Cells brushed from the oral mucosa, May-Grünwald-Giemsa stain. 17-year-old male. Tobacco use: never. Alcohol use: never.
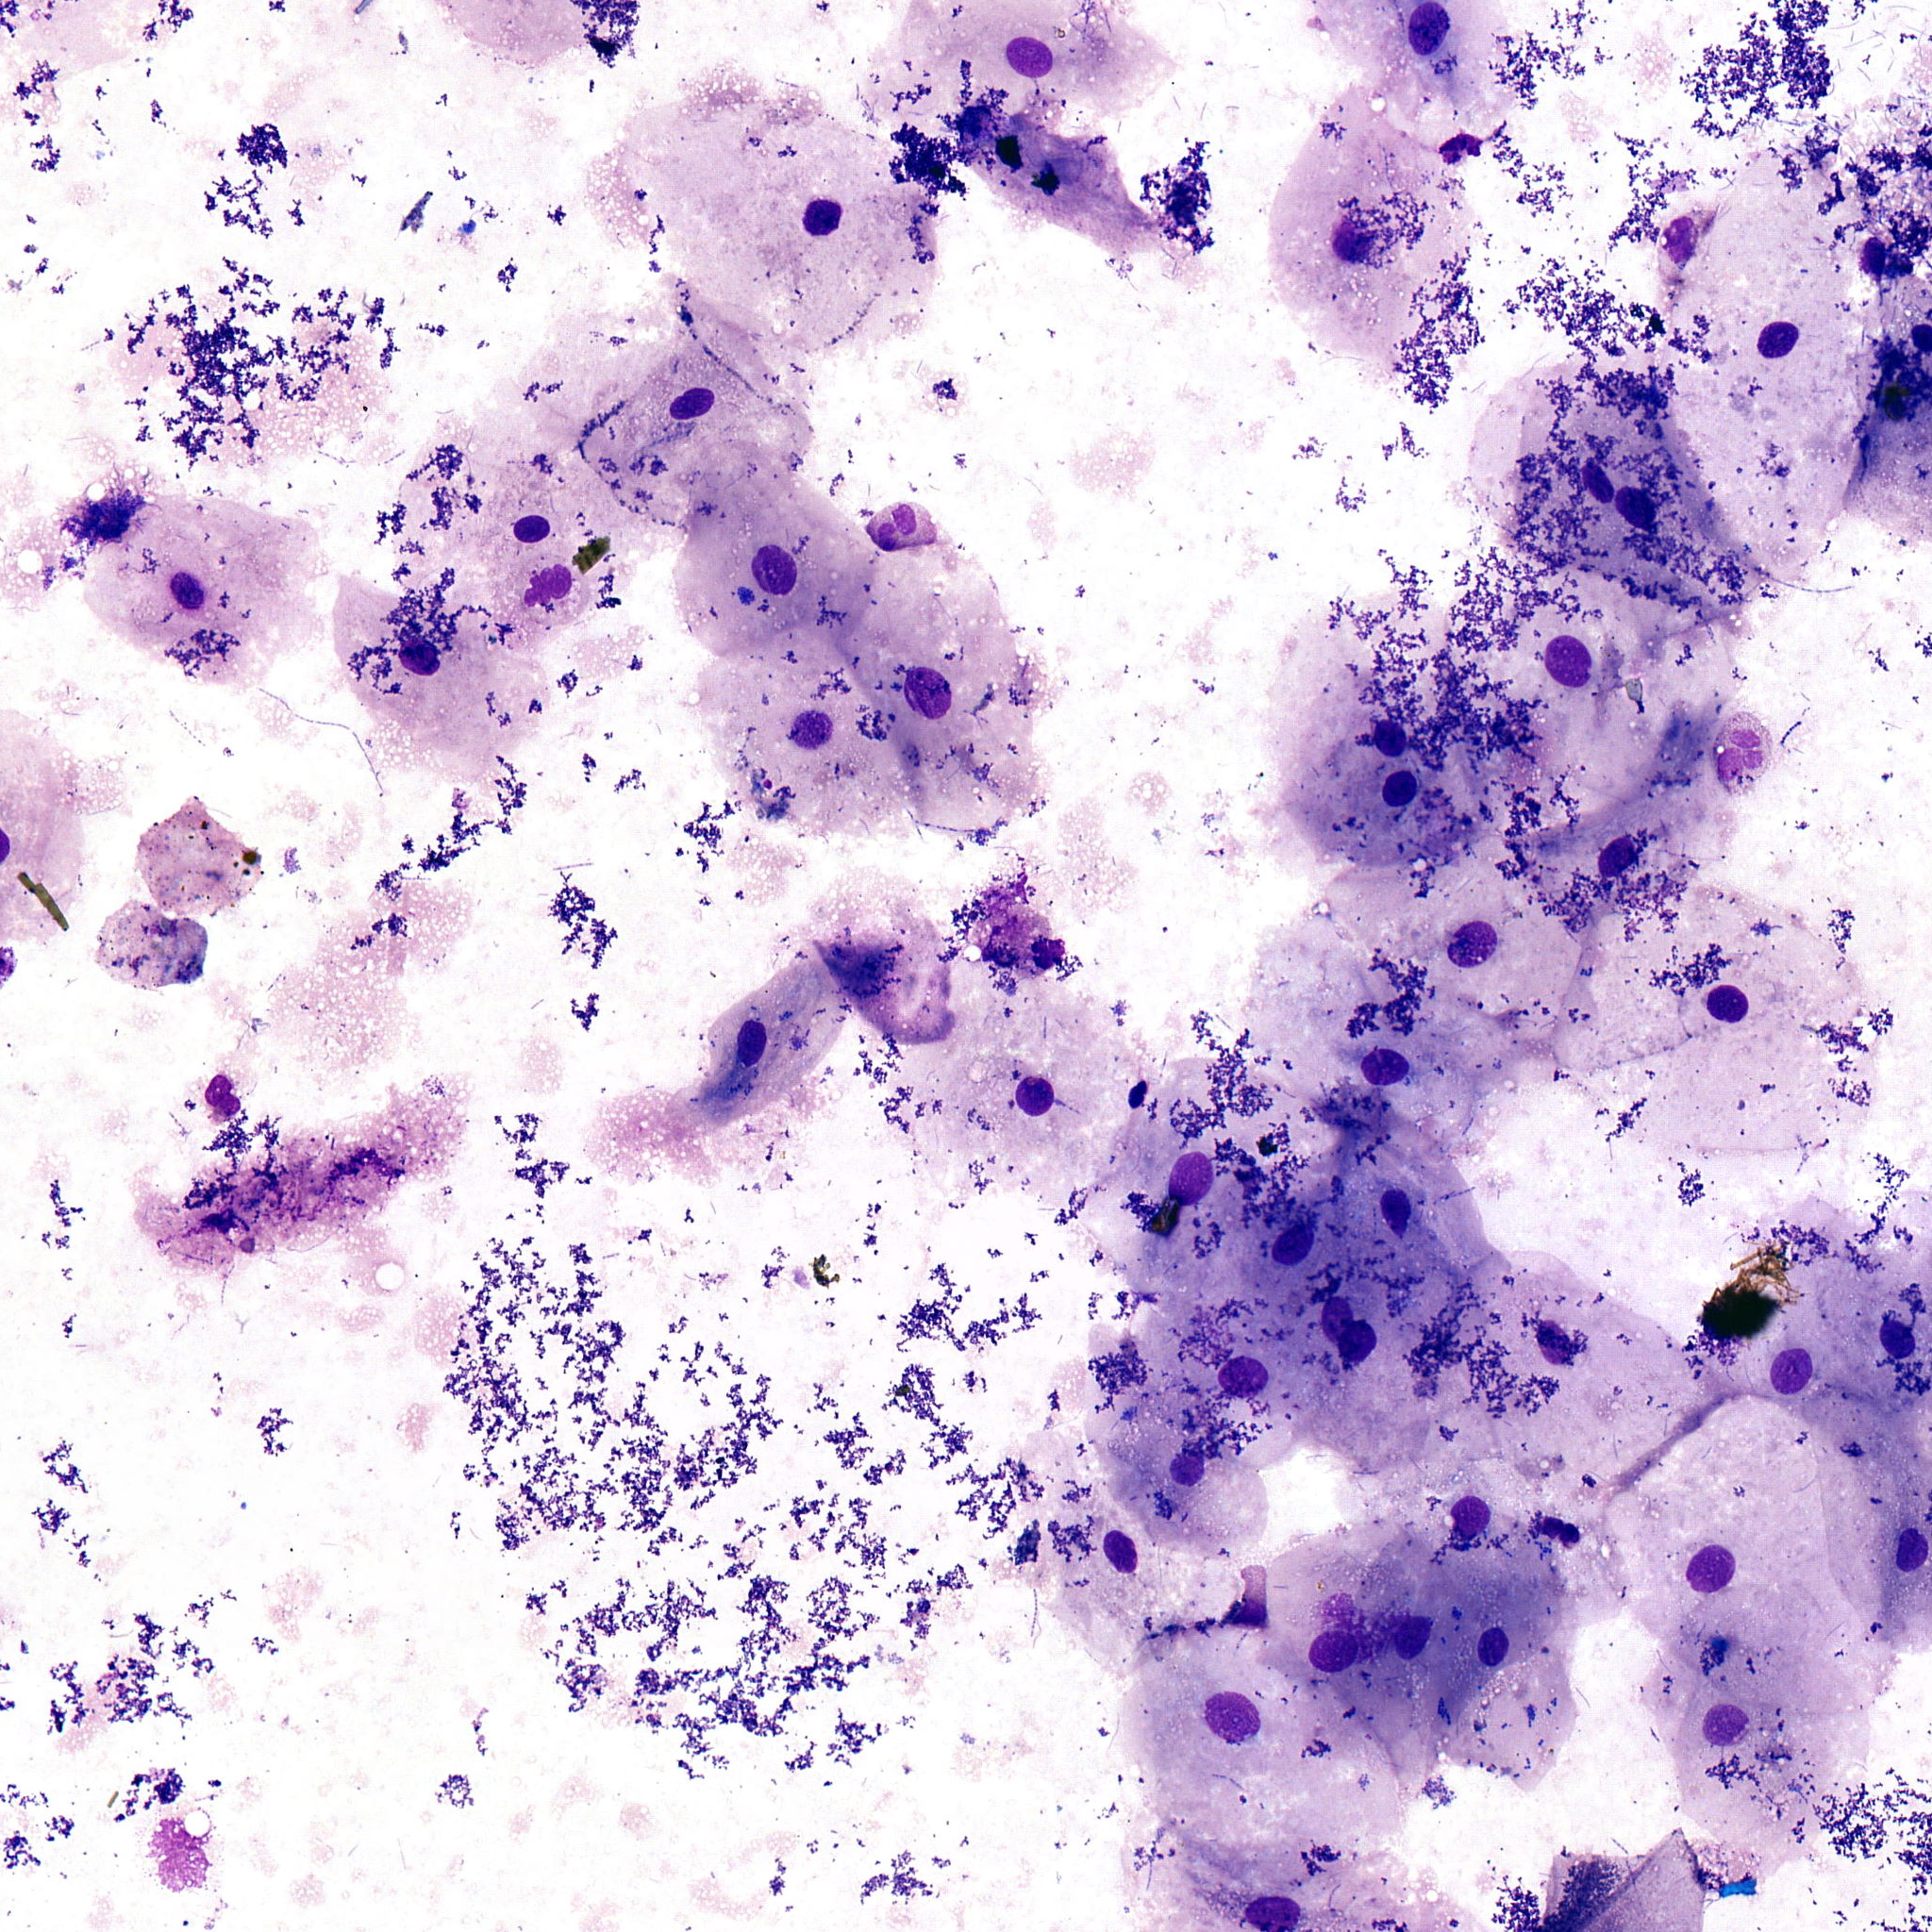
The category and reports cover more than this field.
The sample was graded category I on a scale from I to IV: normal or benign squamous epithelial cells, no cytological atypia.
First report, for the patient: Normal.
Second report, for this slide: NILM.
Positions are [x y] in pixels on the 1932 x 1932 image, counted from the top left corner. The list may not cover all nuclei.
Nuclei: [1430 30]; [1029 57]; [823 216]; [1352 240]; [1778 340]; [693 404]; [1599 484]; [1636 508]; [533 529]; [774 569]; [187 590]; [419 657]; [1568 661]; [928 692]; [810 730]; [1390 738]; [1400 789]; [1618 856]; [1474 945]; [1727 1004]; [751 1043]; [1385 1068]; [1034 1097]; [1191 1178]; [1397 1212]; [1293 1245]; [1338 1318]; [1898 1339]; [1555 1342]; [1792 1372]; [1242 1377]; [1186 1470]; [1470 1519]; [1913 1549]; [1119 1552]; [1710 1568]; [1413 1638]; [1494 1647]; [1334 1651]; [1232 1716]; [1728 1725]; [1273 1914]